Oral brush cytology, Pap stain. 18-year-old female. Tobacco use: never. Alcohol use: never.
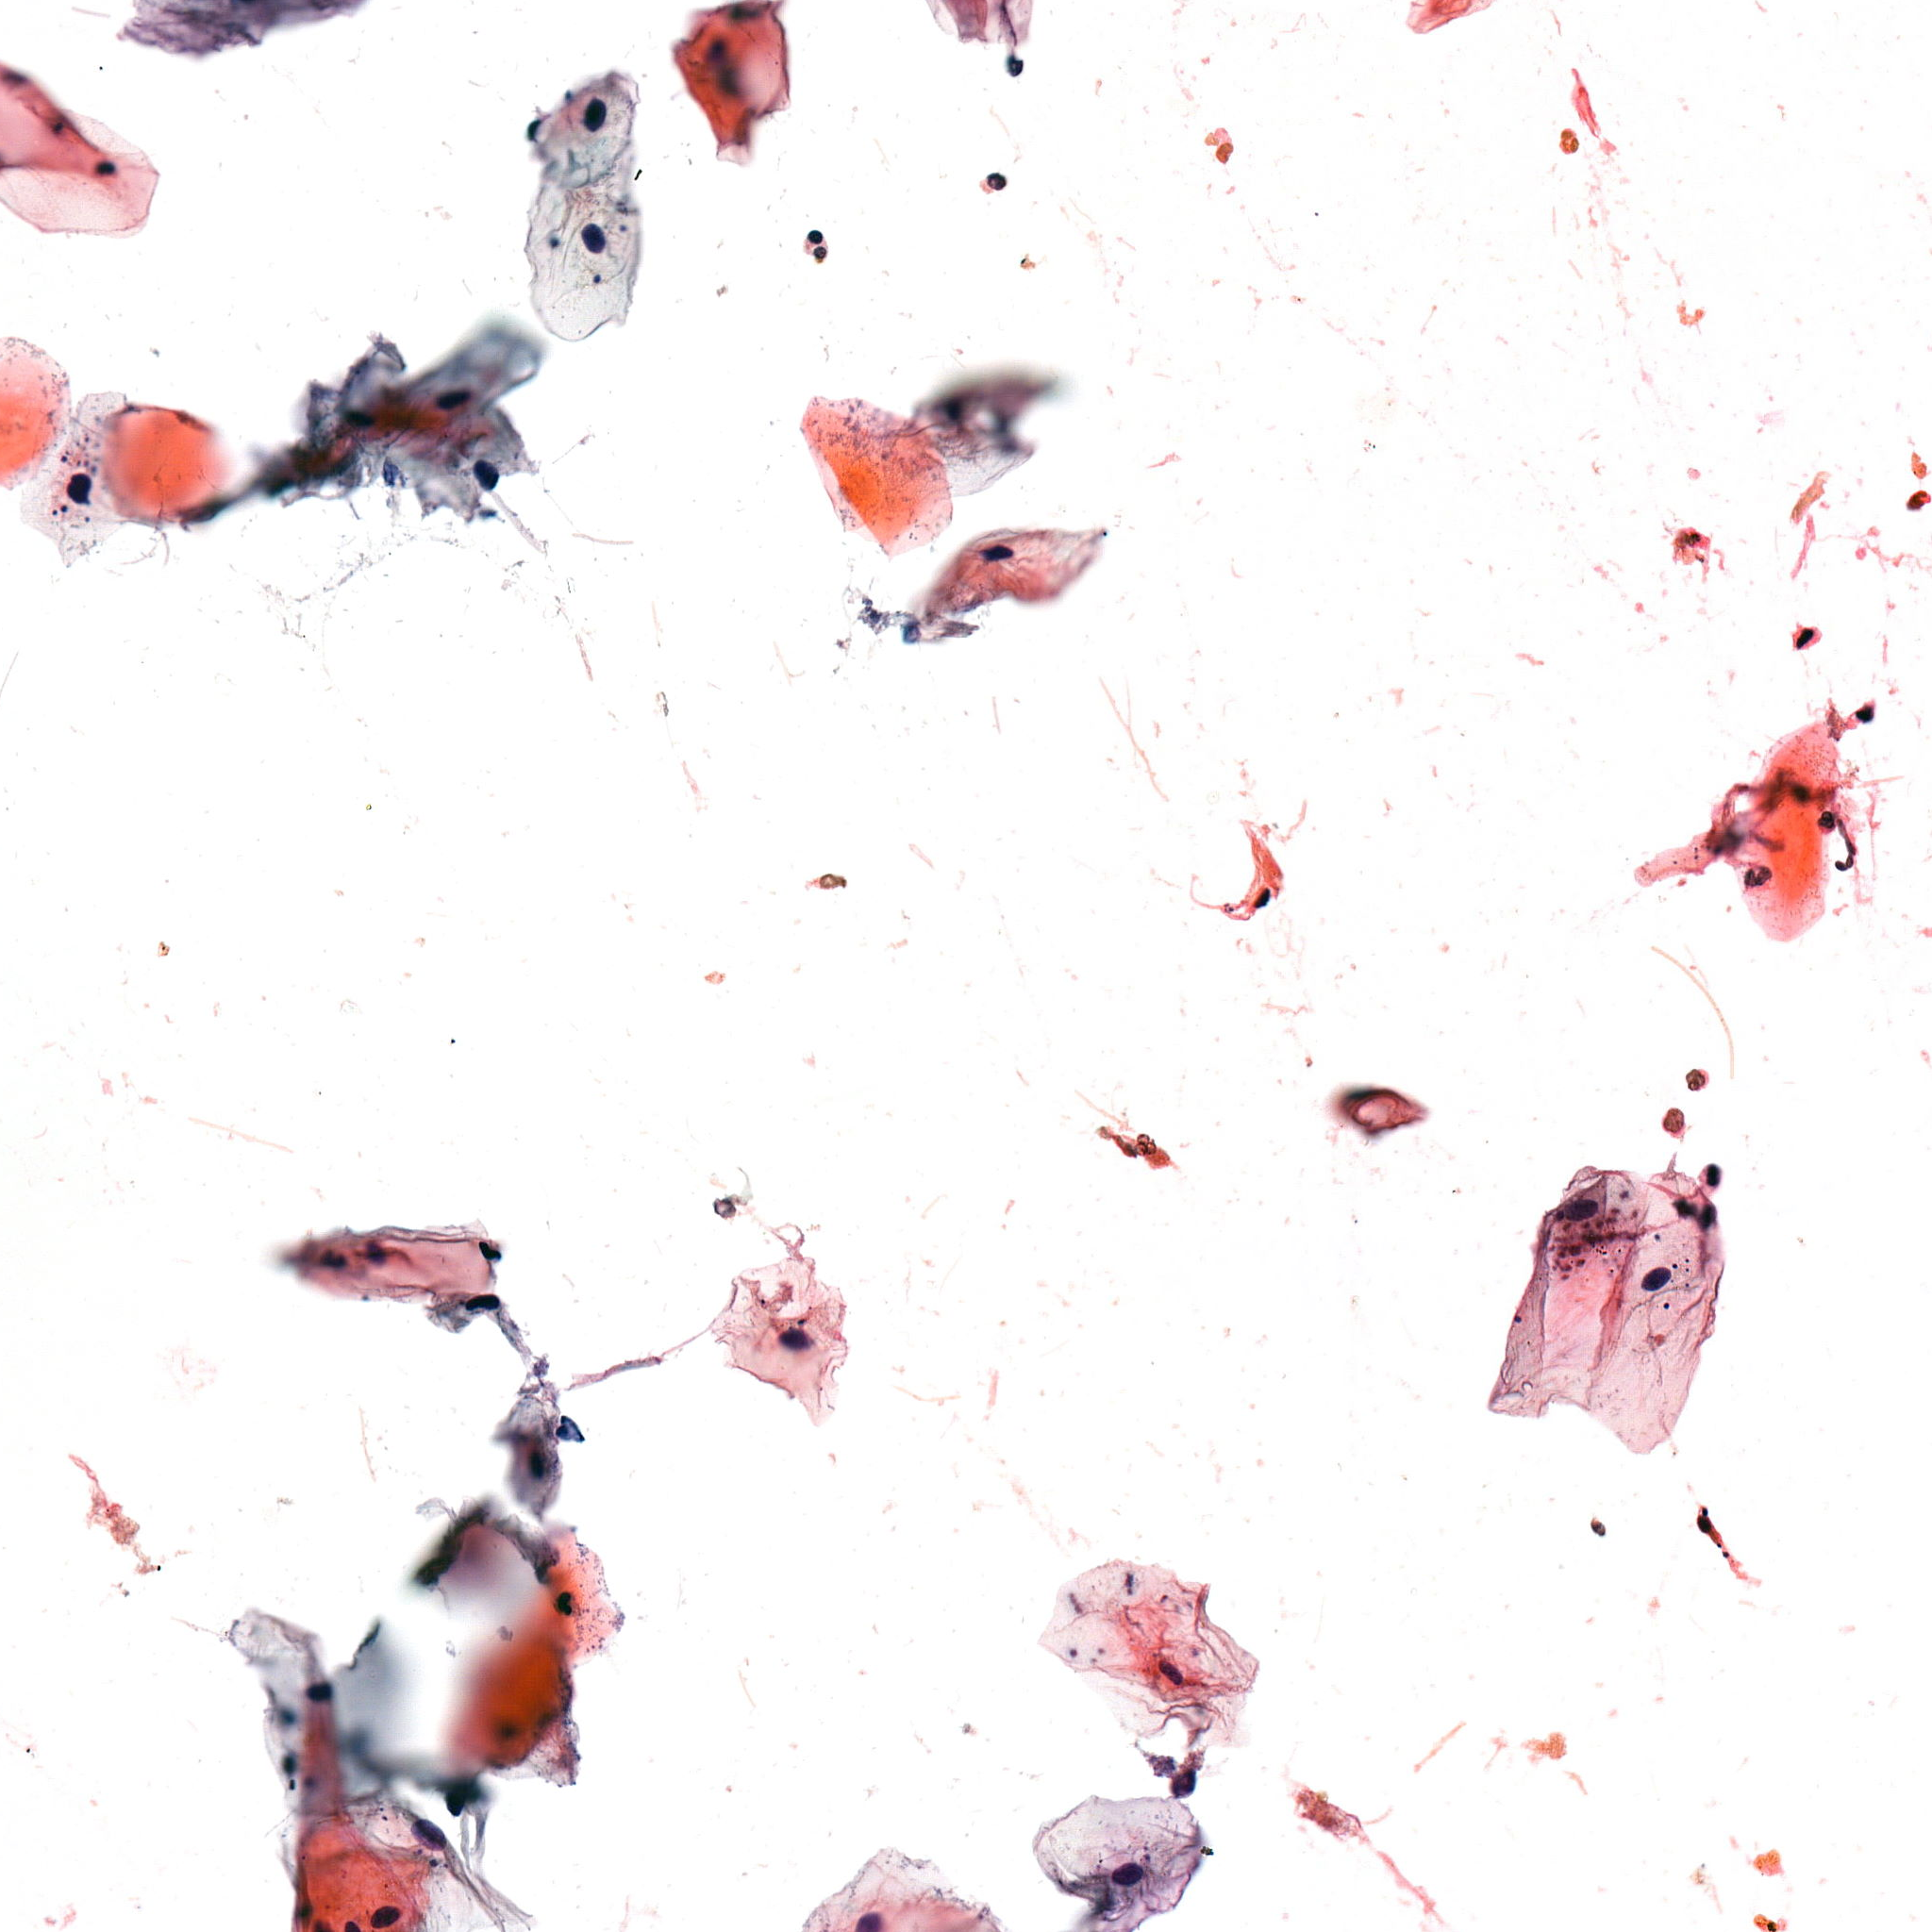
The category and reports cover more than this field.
Sample category I (scale I to IV): normal or benign squamous epithelial cells, no cytological atypia.
Patient's initial cytology report: Normal.
Review of this slide: NILM.
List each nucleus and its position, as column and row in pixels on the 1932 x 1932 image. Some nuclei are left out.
Nuclei: column 595, row 116; column 105, row 168; column 593, row 238; column 453, row 399; column 485, row 475; column 78, row 488; column 997, row 553; column 1758, row 875; column 1580, row 1209; column 1656, row 1278; column 796, row 1338; column 1170, row 1672; column 429, row 1833; column 1127, row 1874; column 384, row 1916; column 868, row 1922